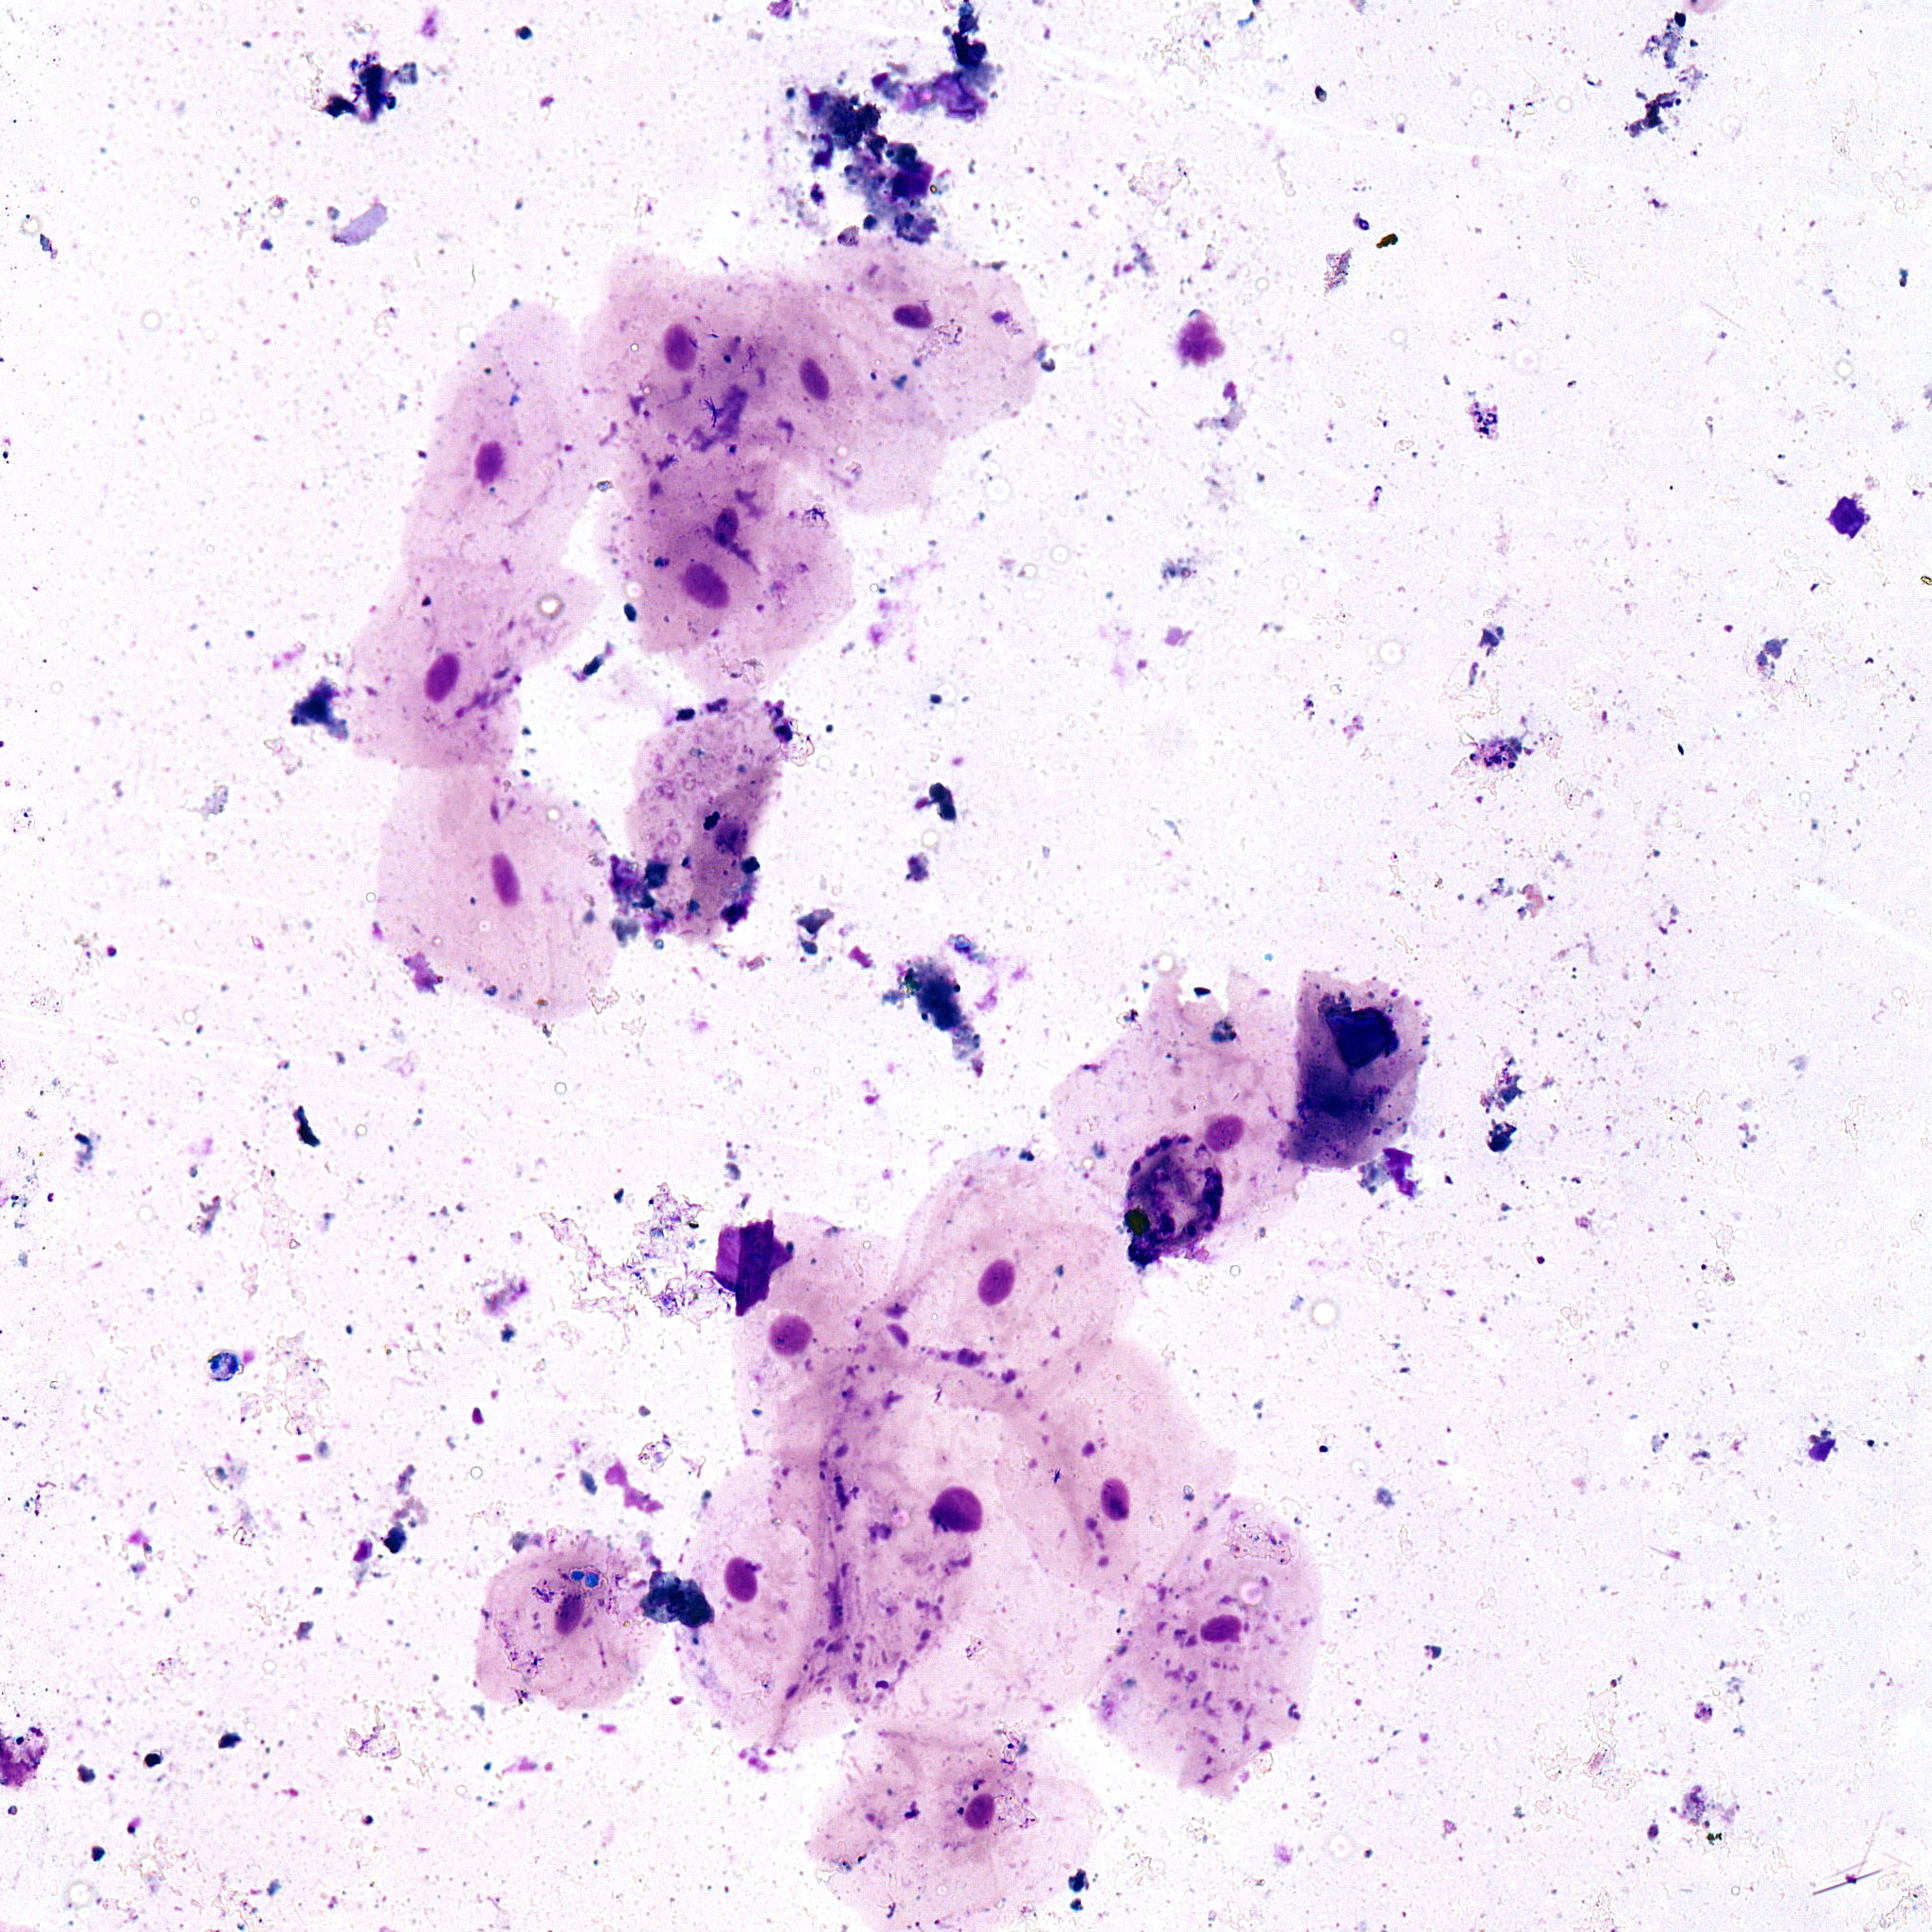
Oral exfoliative cytology (brush sample), MGG stain.
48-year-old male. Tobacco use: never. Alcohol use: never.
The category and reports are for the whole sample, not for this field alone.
Cytological category of the sample: I of IV, normal or benign squamous epithelial cells, no cytological atypia.
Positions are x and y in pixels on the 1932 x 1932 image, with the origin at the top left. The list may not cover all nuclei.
Nuclei: x=913, y=316; x=682, y=348; x=814, y=377; x=488, y=464; x=726, y=525; x=705, y=586; x=441, y=679; x=732, y=838; x=504, y=881; x=1225, y=1133; x=996, y=1283; x=791, y=1335; x=1115, y=1499; x=958, y=1510; x=742, y=1580; x=568, y=1613; x=1221, y=1629; x=980, y=1812
Original report on the patient: Normal.
Later read of this slide: NILM.